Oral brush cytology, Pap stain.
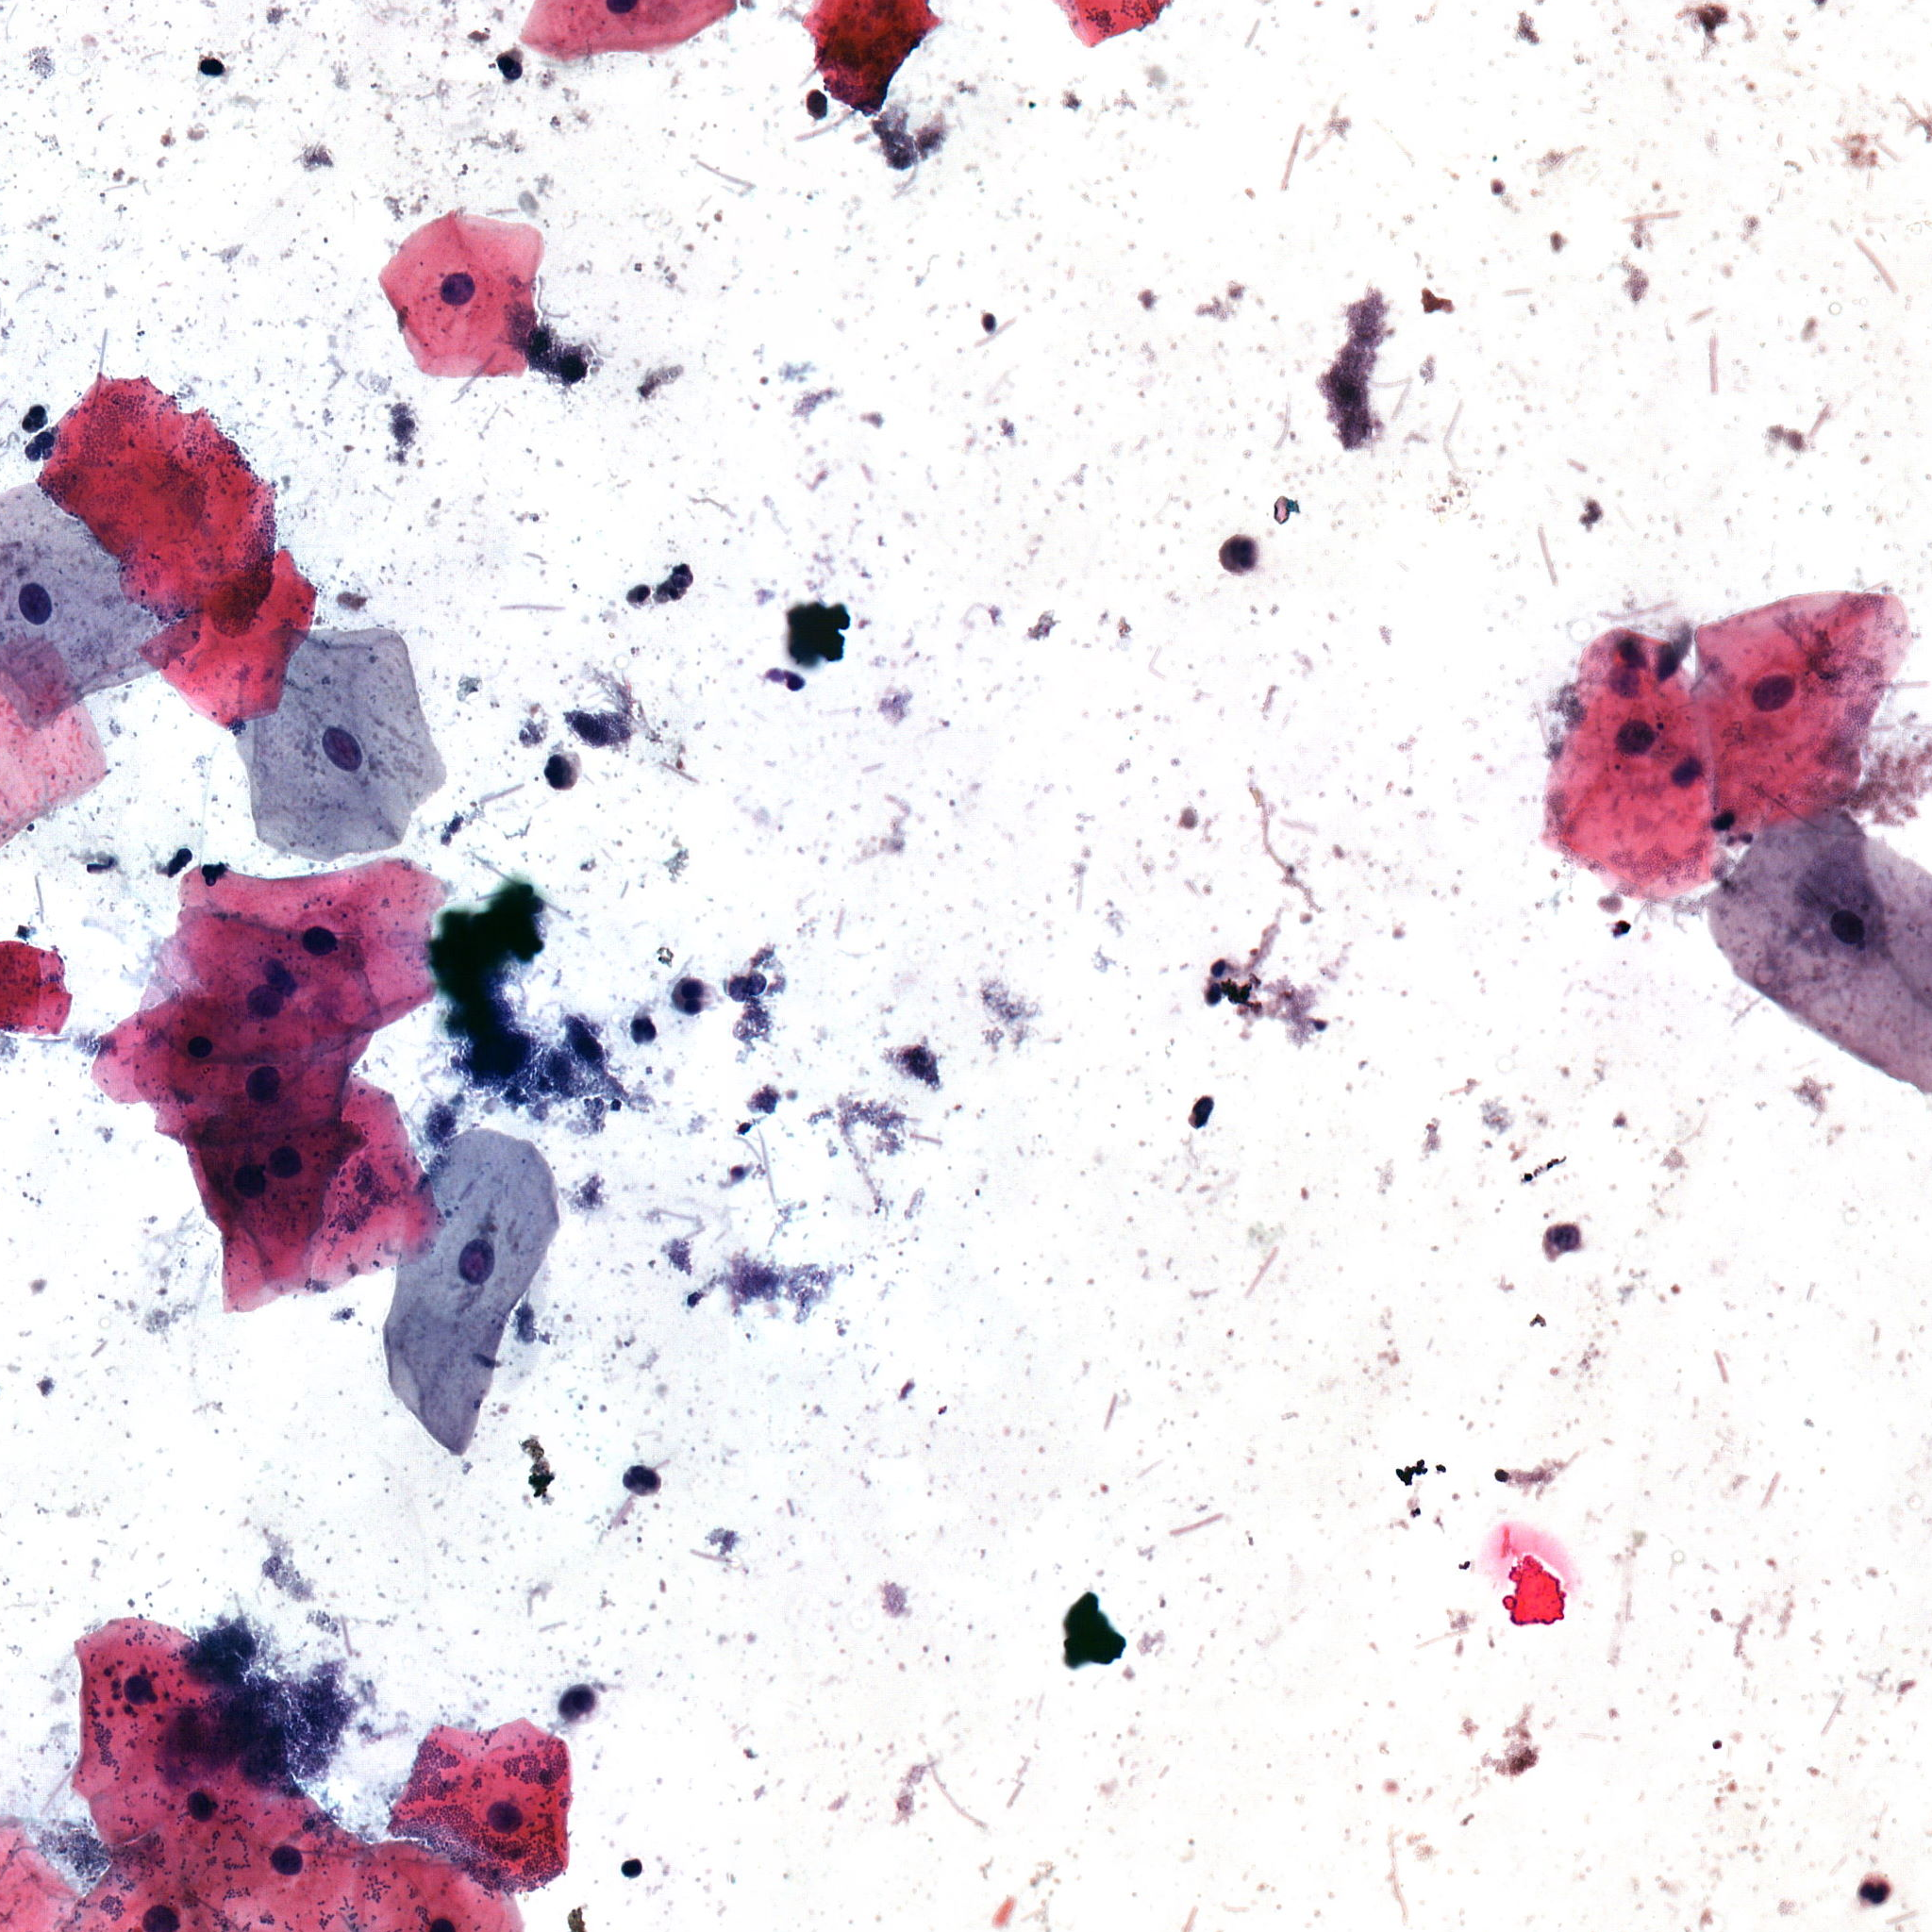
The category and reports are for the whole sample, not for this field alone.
Sample category I (scale I to IV): benign squamous cells without atypia.
Patient's initial cytology report: Normal.
Review of this slide: NILM.
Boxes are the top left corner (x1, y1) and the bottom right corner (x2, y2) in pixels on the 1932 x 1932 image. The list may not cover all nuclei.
Nuclei: x1=606, y1=0, x2=636, y2=11; x1=440, y1=274, x2=474, y2=306; x1=20, y1=584, x2=51, y2=625; x1=1751, y1=676, x2=1794, y2=711; x1=1614, y1=722, x2=1657, y2=755; x1=323, y1=728, x2=362, y2=770; x1=1672, y1=759, x2=1703, y2=787; x1=1831, y1=910, x2=1865, y2=942; x1=303, y1=927, x2=335, y2=956; x1=250, y1=986, x2=282, y2=1018; x1=246, y1=1066, x2=279, y2=1102; x1=271, y1=1147, x2=301, y2=1177; x1=234, y1=1166, x2=266, y2=1196; x1=458, y1=1240, x2=495, y2=1283; x1=125, y1=1676, x2=153, y2=1704; x1=189, y1=1792, x2=212, y2=1820; x1=488, y1=1801, x2=522, y2=1831; x1=271, y1=1846, x2=303, y2=1874; x1=142, y1=1905, x2=178, y2=1932; x1=430, y1=1920, x2=455, y2=1932